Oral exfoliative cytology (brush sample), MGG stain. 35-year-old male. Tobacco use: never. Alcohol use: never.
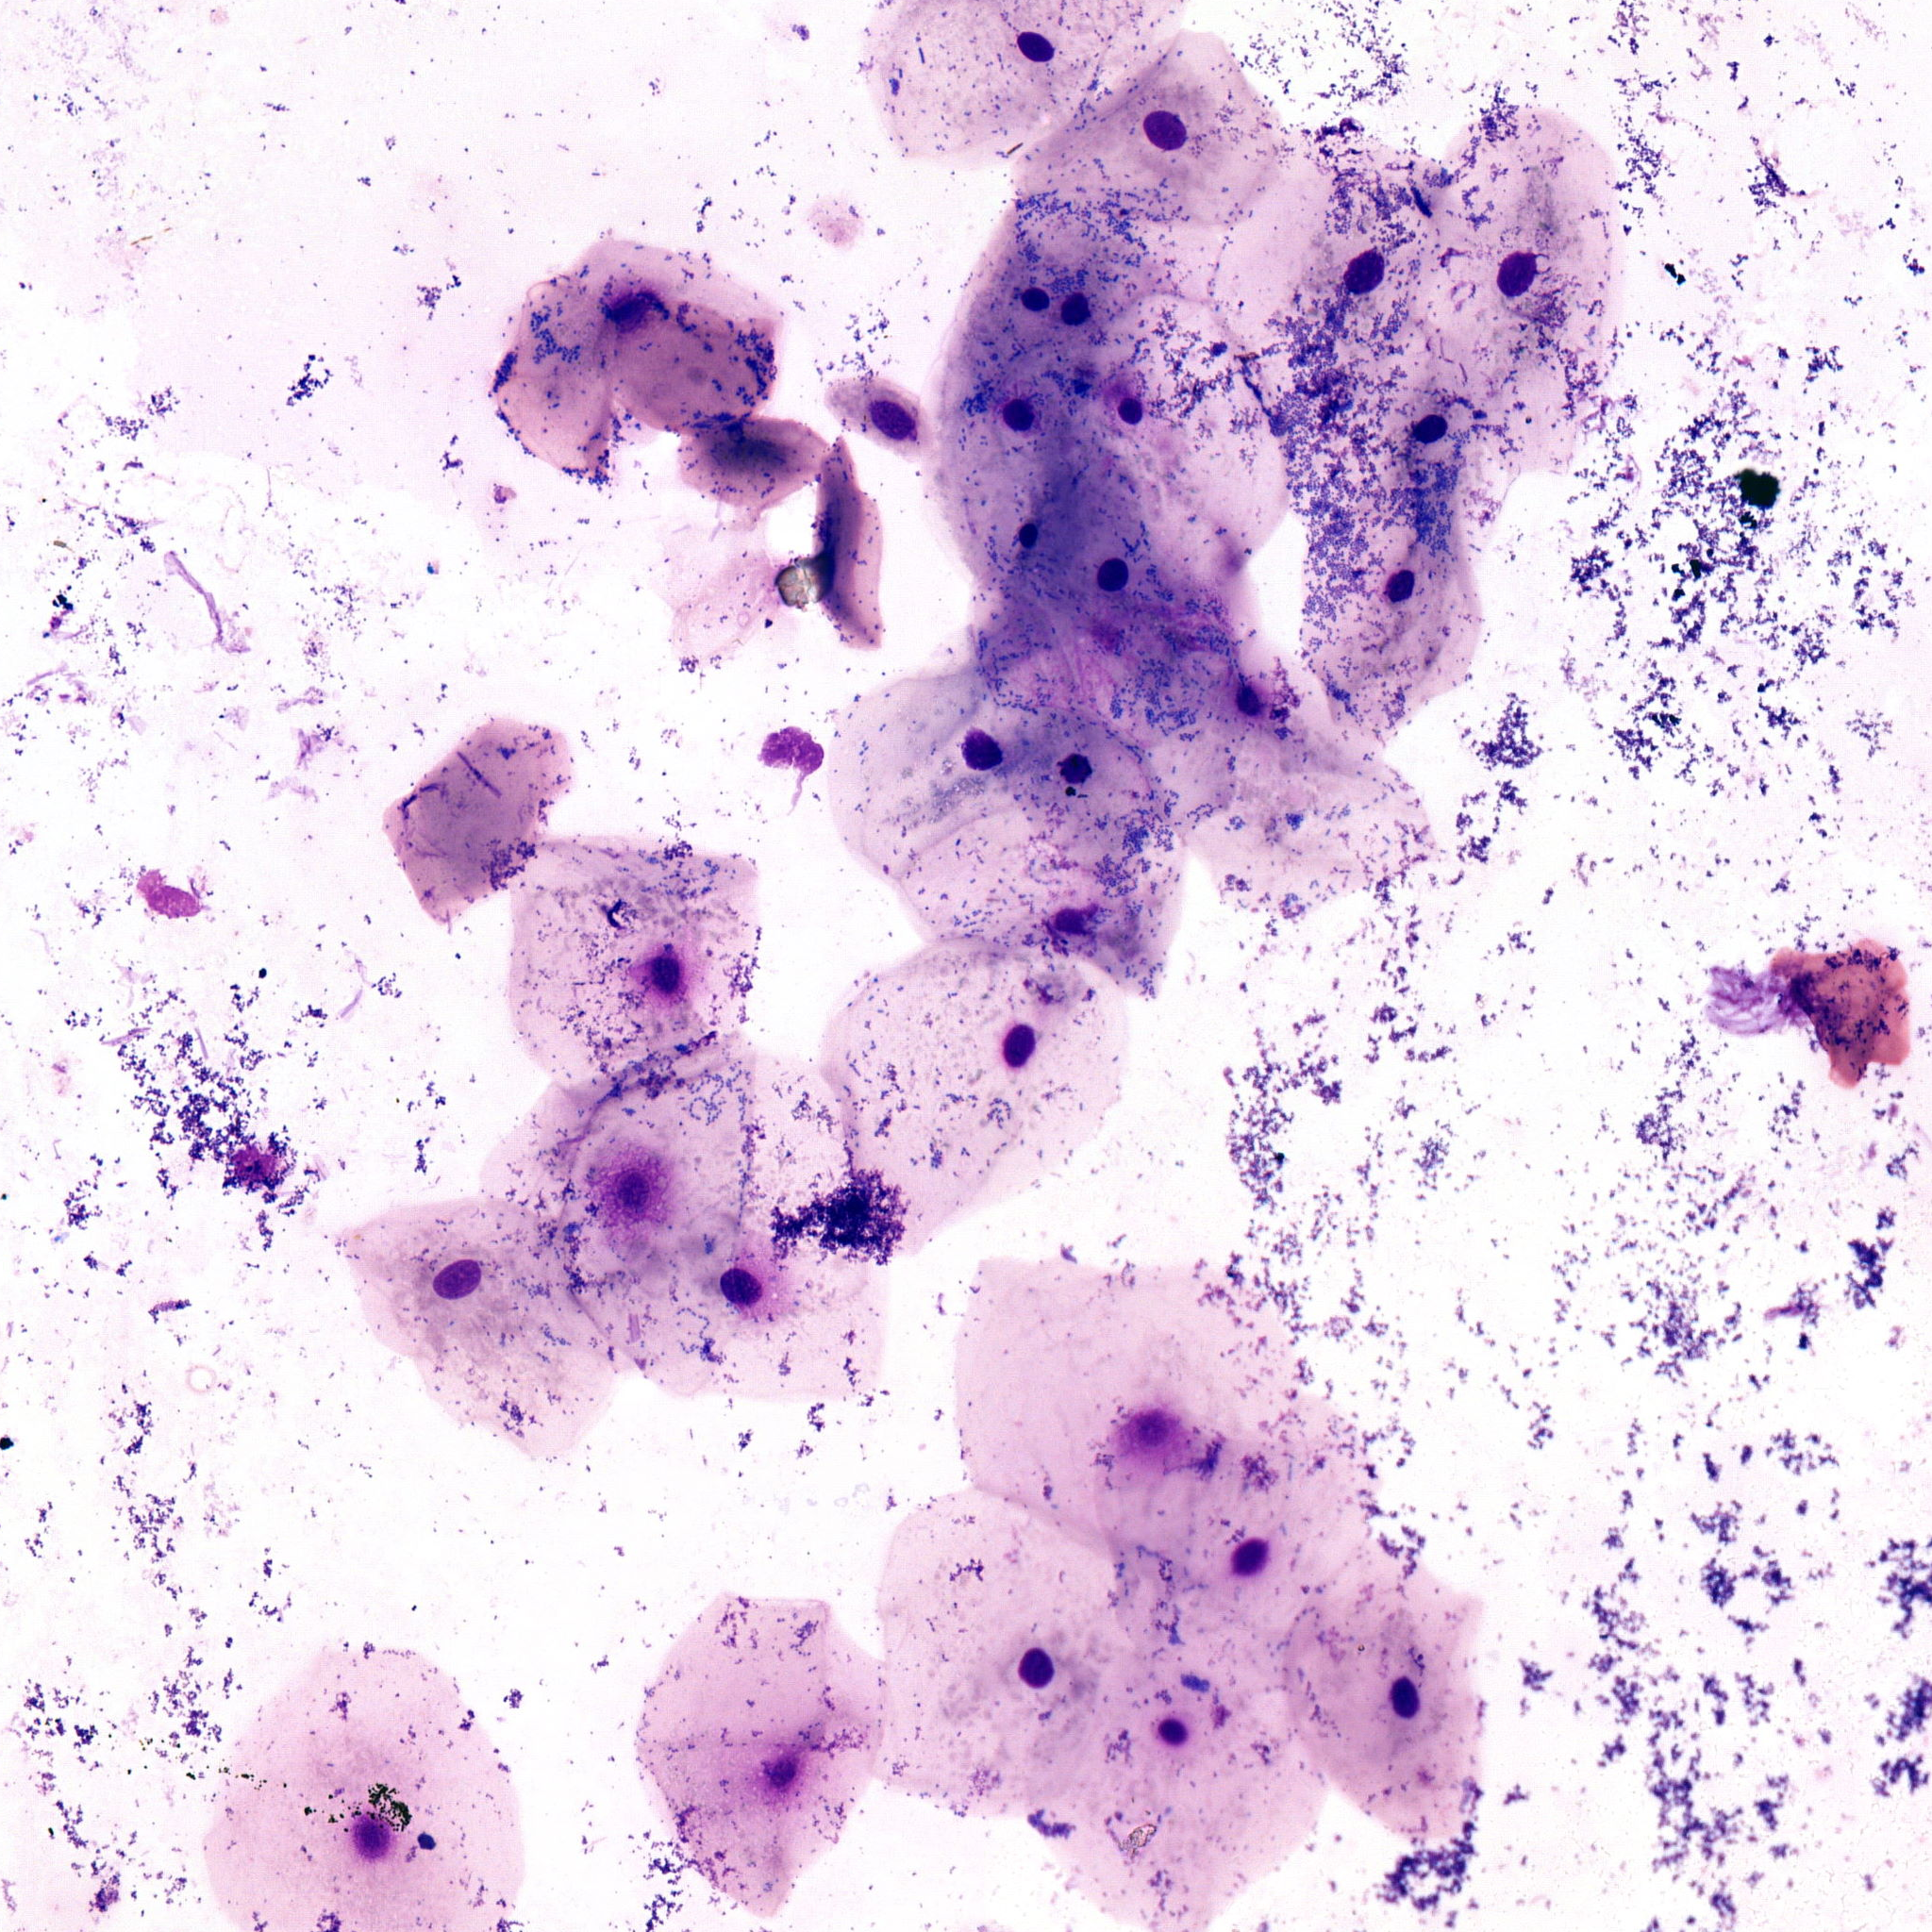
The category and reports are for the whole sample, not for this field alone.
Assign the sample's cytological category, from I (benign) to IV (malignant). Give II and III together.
Category I: normal or benign squamous epithelial cells, no cytological atypia.
Original report on the patient: Normal.
Later read of this slide: NILM.
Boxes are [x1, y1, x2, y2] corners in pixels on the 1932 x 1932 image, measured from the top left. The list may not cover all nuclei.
Nuclei: [1016, 31, 1055, 62]; [1142, 110, 1187, 150]; [1342, 248, 1385, 294]; [1496, 251, 1538, 296]; [1023, 289, 1048, 309]; [1062, 294, 1089, 325]; [1117, 396, 1143, 425]; [1001, 398, 1035, 431]; [867, 398, 917, 441]; [1410, 413, 1448, 443]; [1019, 525, 1037, 547]; [1096, 557, 1128, 592]; [1383, 569, 1415, 603]; [1234, 680, 1264, 716]; [960, 729, 1004, 770]; [1058, 752, 1092, 787]; [647, 948, 683, 994]; [1001, 1023, 1037, 1069]; [615, 1169, 648, 1212]; [432, 1258, 482, 1300]; [720, 1270, 760, 1303]; [1230, 1537, 1270, 1576]; [1017, 1647, 1055, 1689]; [1389, 1676, 1421, 1718]; [1156, 1716, 1189, 1745]; [353, 1818, 390, 1857]